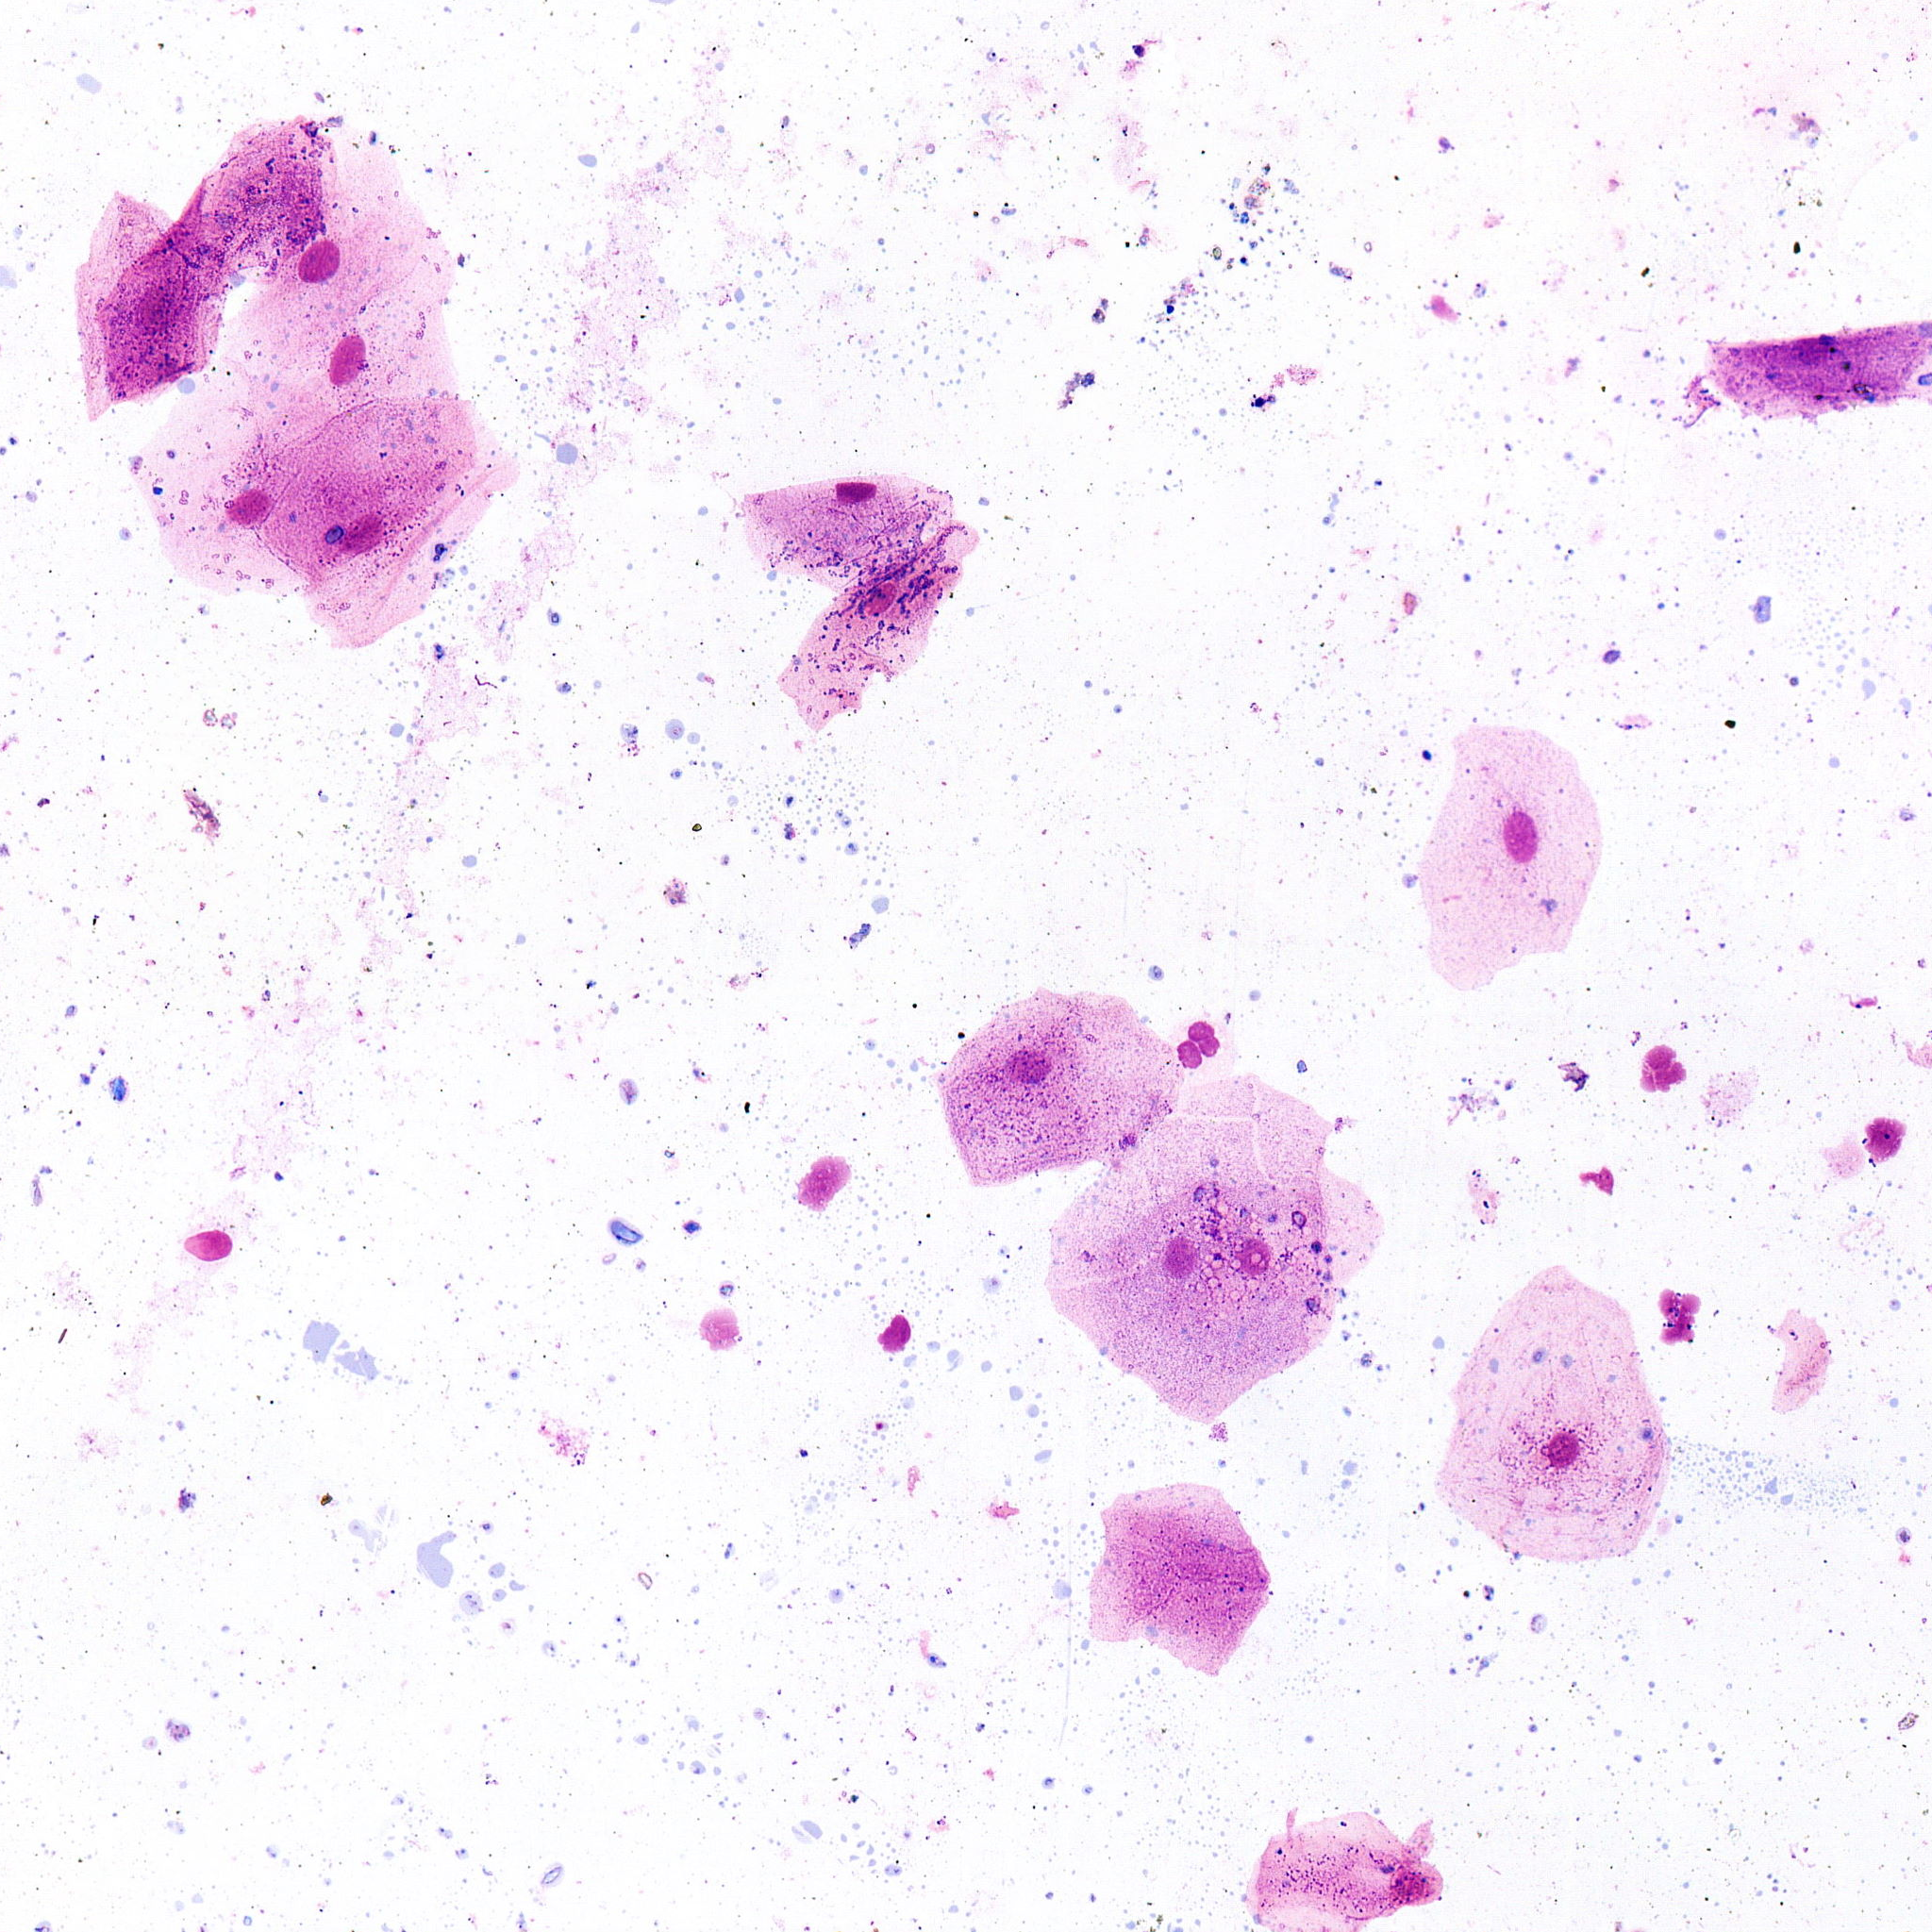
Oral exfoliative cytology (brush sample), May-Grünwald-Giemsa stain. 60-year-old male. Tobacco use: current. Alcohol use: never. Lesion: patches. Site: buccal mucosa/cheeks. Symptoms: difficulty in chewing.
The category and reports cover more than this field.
Sample category I (scale I to IV): benign squamous cells without atypia.
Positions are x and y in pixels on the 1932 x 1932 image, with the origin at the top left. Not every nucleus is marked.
Nuclei: x=319, y=262; x=347, y=359; x=856, y=495; x=249, y=509; x=361, y=534; x=880, y=599; x=1521, y=837; x=1028, y=1068; x=1253, y=1258; x=1180, y=1259; x=1563, y=1449; x=1412, y=1885
Patient's initial cytology report: Normal.
Review of this slide: NILM.